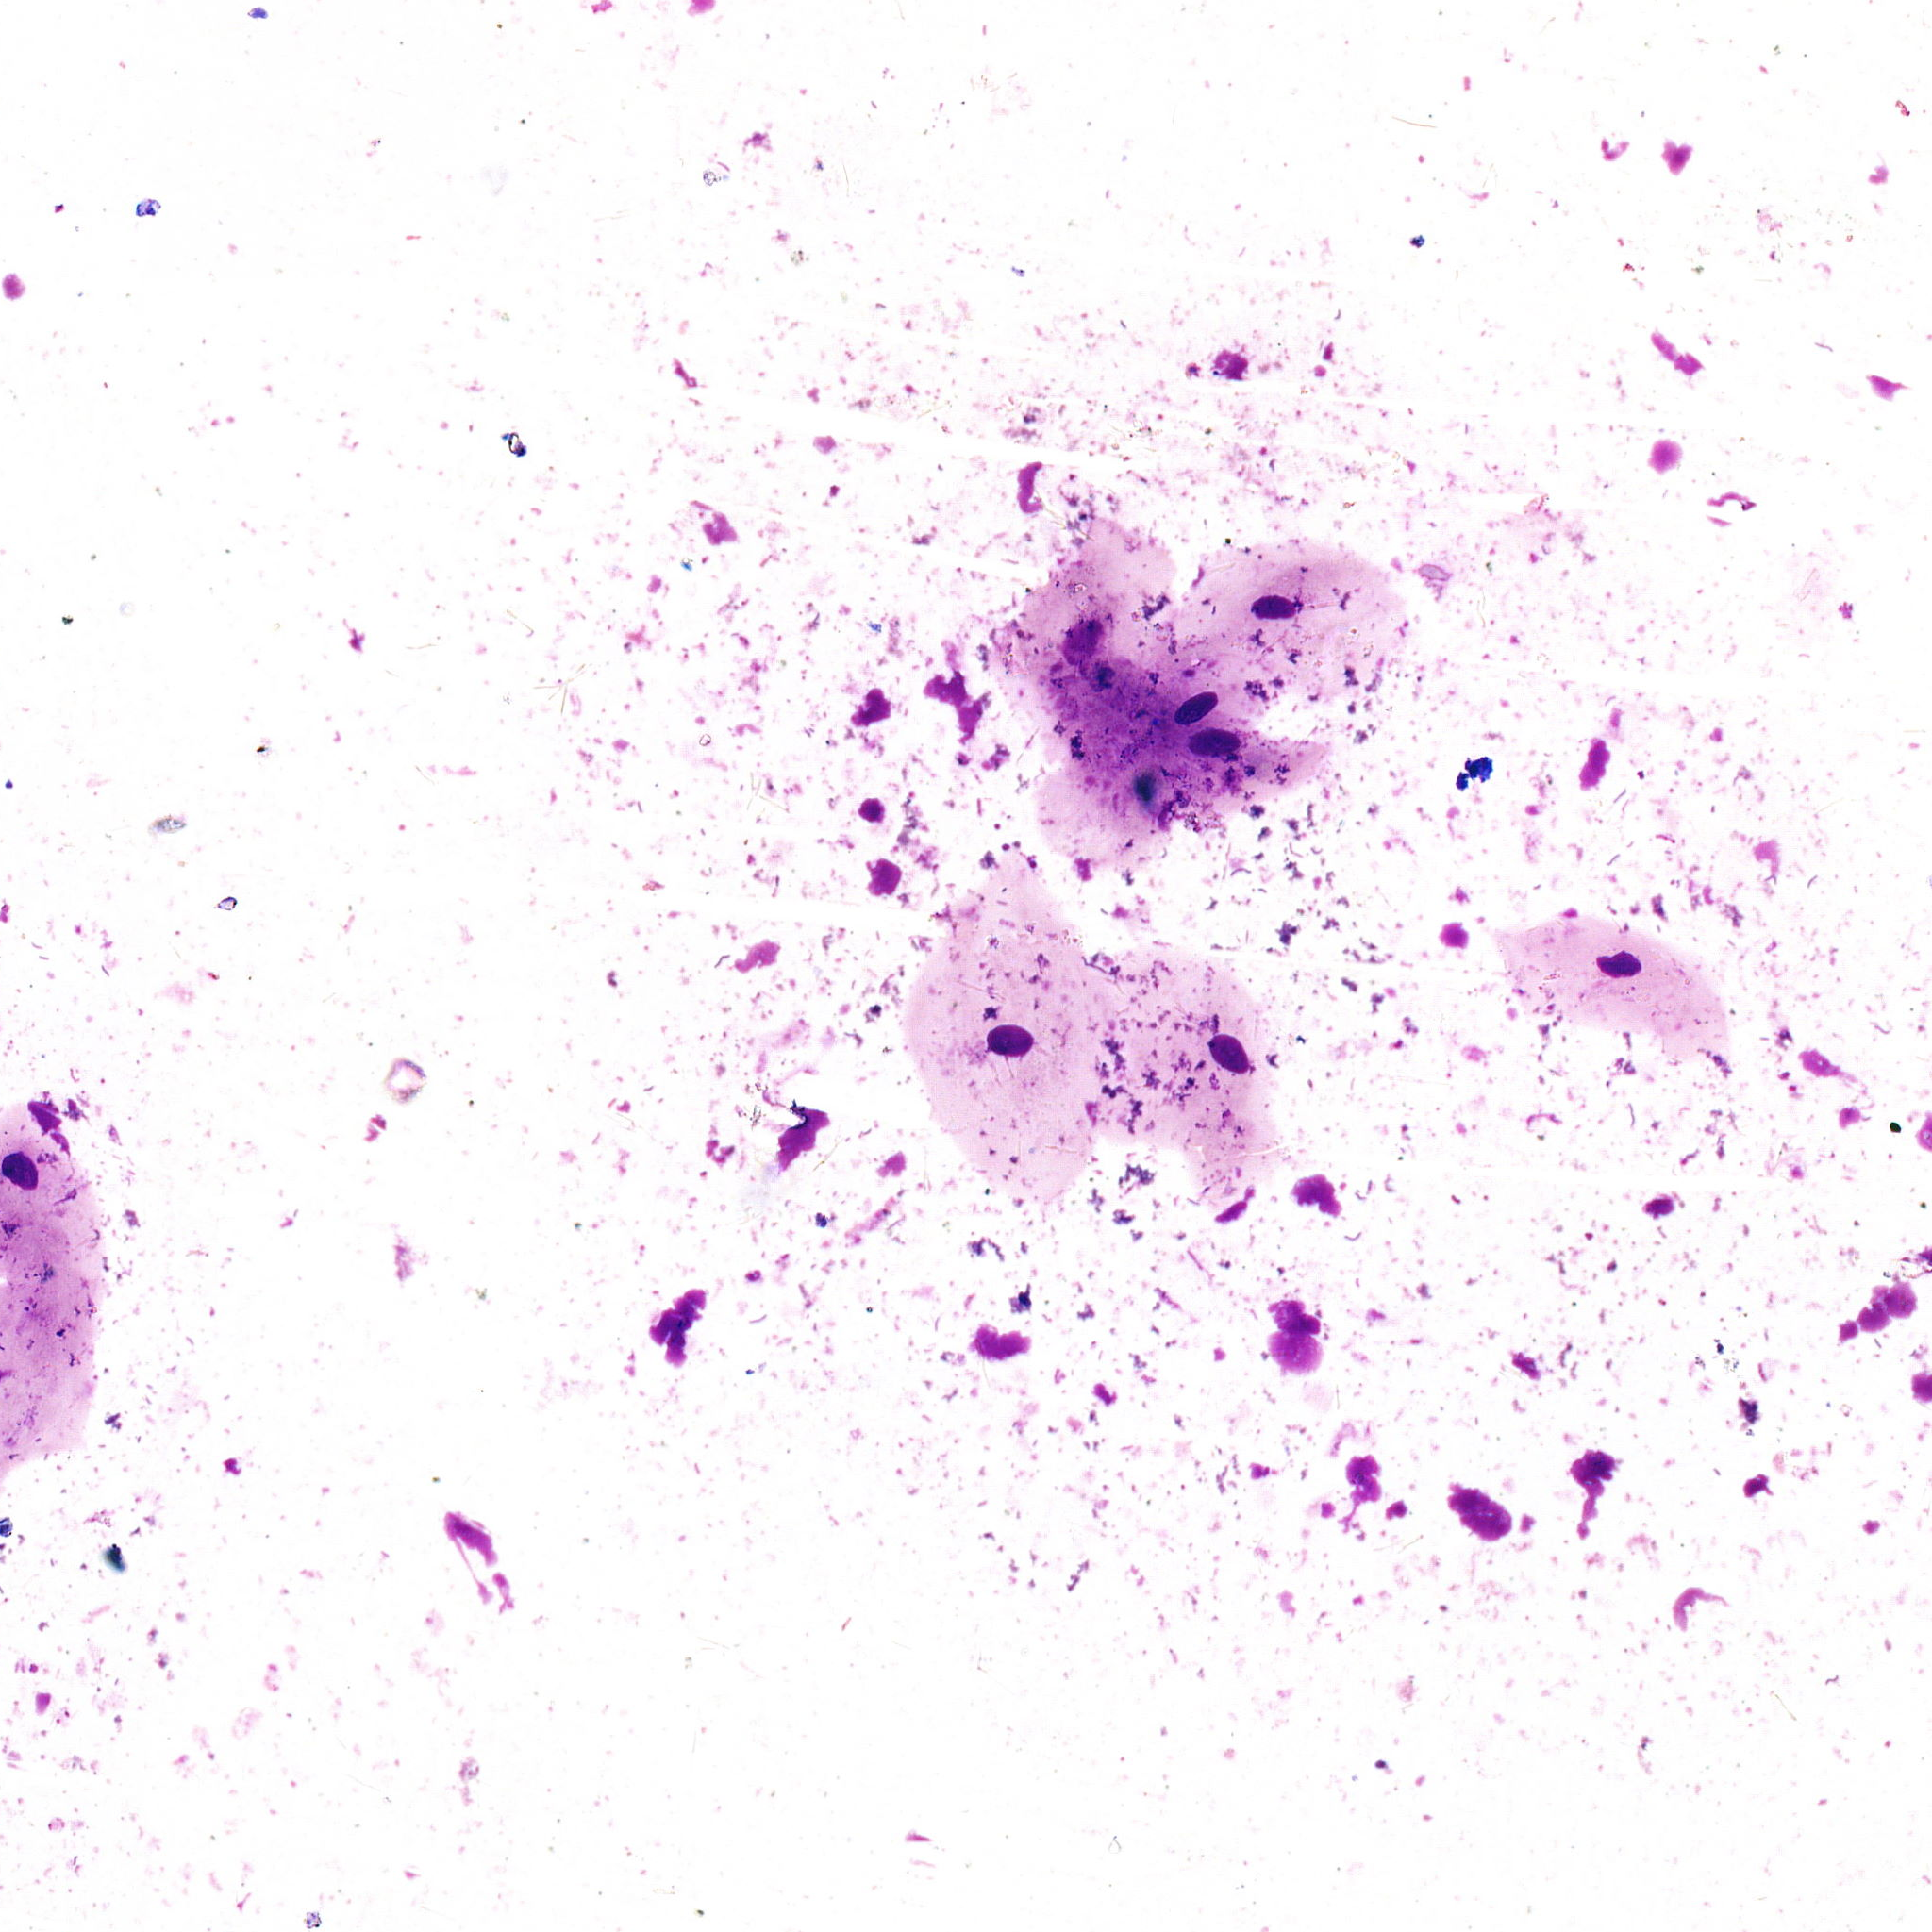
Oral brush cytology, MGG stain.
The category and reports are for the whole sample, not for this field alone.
Cytological category of the sample: I of IV, benign squamous cells without atypia.
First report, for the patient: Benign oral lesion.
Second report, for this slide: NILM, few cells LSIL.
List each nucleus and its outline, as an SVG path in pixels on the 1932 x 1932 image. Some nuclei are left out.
- d="M1250 607L1251 614L1261 622L1281 617H1294L1298 613V604L1294 600L1281 595L1259 596Z": nucleus
- d="M1064 640L1066 660L1070 666L1077 667L1097 655L1099 647L1107 637L1106 622L1100 619L1077 622L1070 627Z": nucleus
- d="M1175 713L1176 723H1193L1215 708L1218 701V693H1215V691H1198L1185 701Z": nucleus
- d="M1190 738L1191 750L1199 755L1228 754L1235 751L1240 743V737L1237 734L1221 728H1202L1195 731Z": nucleus
- d="M1133 777L1134 791L1145 802H1148L1156 792L1154 774L1144 772L1136 774Z": nucleus
- d="M1594 958L1598 967L1613 979L1639 975L1643 971L1641 962L1624 950L1621 951L1616 957H1596Z": nucleus
- d="M987 1034L989 1050L994 1056H1026L1030 1054L1034 1044L1033 1035L1019 1025L999 1024Z": nucleus
- d="M1208 1041L1210 1057L1216 1063L1238 1074L1250 1072L1251 1063L1248 1054L1238 1038L1231 1035L1219 1034Z": nucleus
- d="M1 1160V1172L5 1178L14 1182L25 1191H33L40 1187V1174L36 1164L24 1153L18 1151L6 1156Z": nucleus